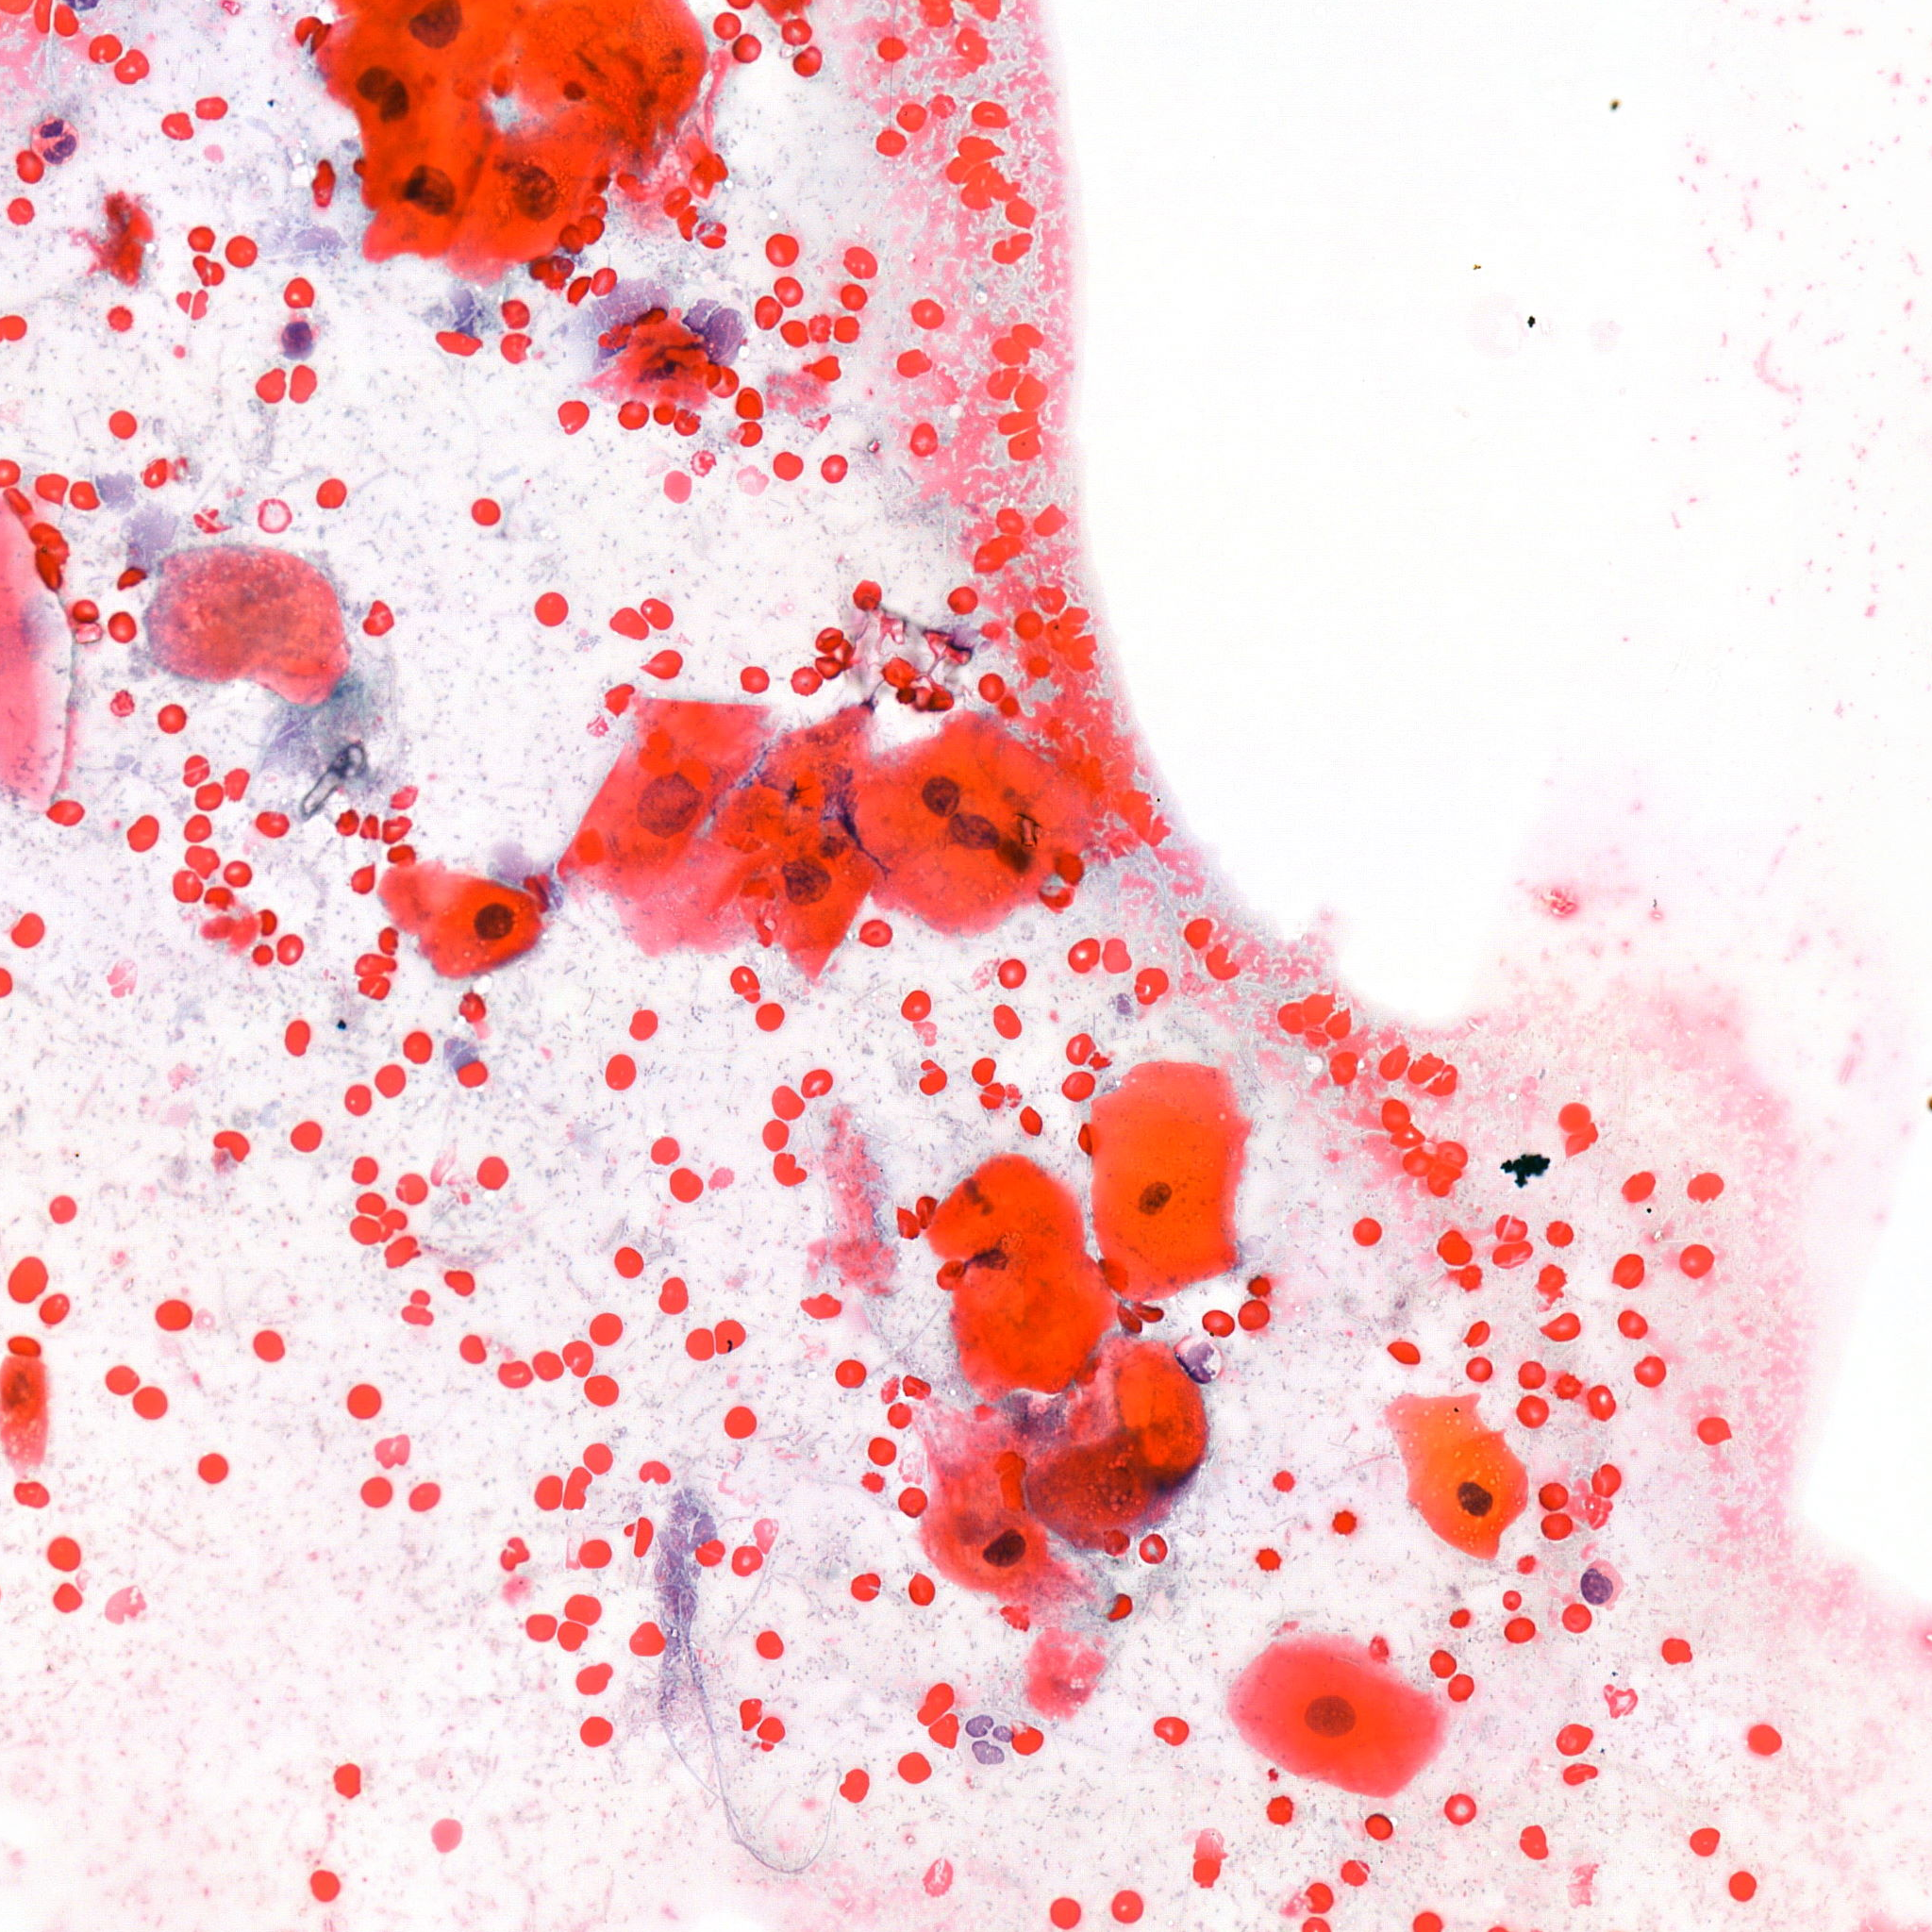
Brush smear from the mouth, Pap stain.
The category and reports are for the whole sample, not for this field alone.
The sample was graded category IV on a scale from I to IV: malignant cells with marked atypia.
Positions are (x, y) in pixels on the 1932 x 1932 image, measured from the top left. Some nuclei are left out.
Nuclei: (435, 24); (383, 94); (429, 190); (539, 196); (941, 796); (671, 804); (974, 831); (806, 881); (494, 921); (1154, 1198); (991, 1259); (1474, 1499); (1004, 1549); (1330, 1716)
Original report on the patient: Squamous cell carcinoma.
Later read of this slide: Cell quantity adequate, SCC.